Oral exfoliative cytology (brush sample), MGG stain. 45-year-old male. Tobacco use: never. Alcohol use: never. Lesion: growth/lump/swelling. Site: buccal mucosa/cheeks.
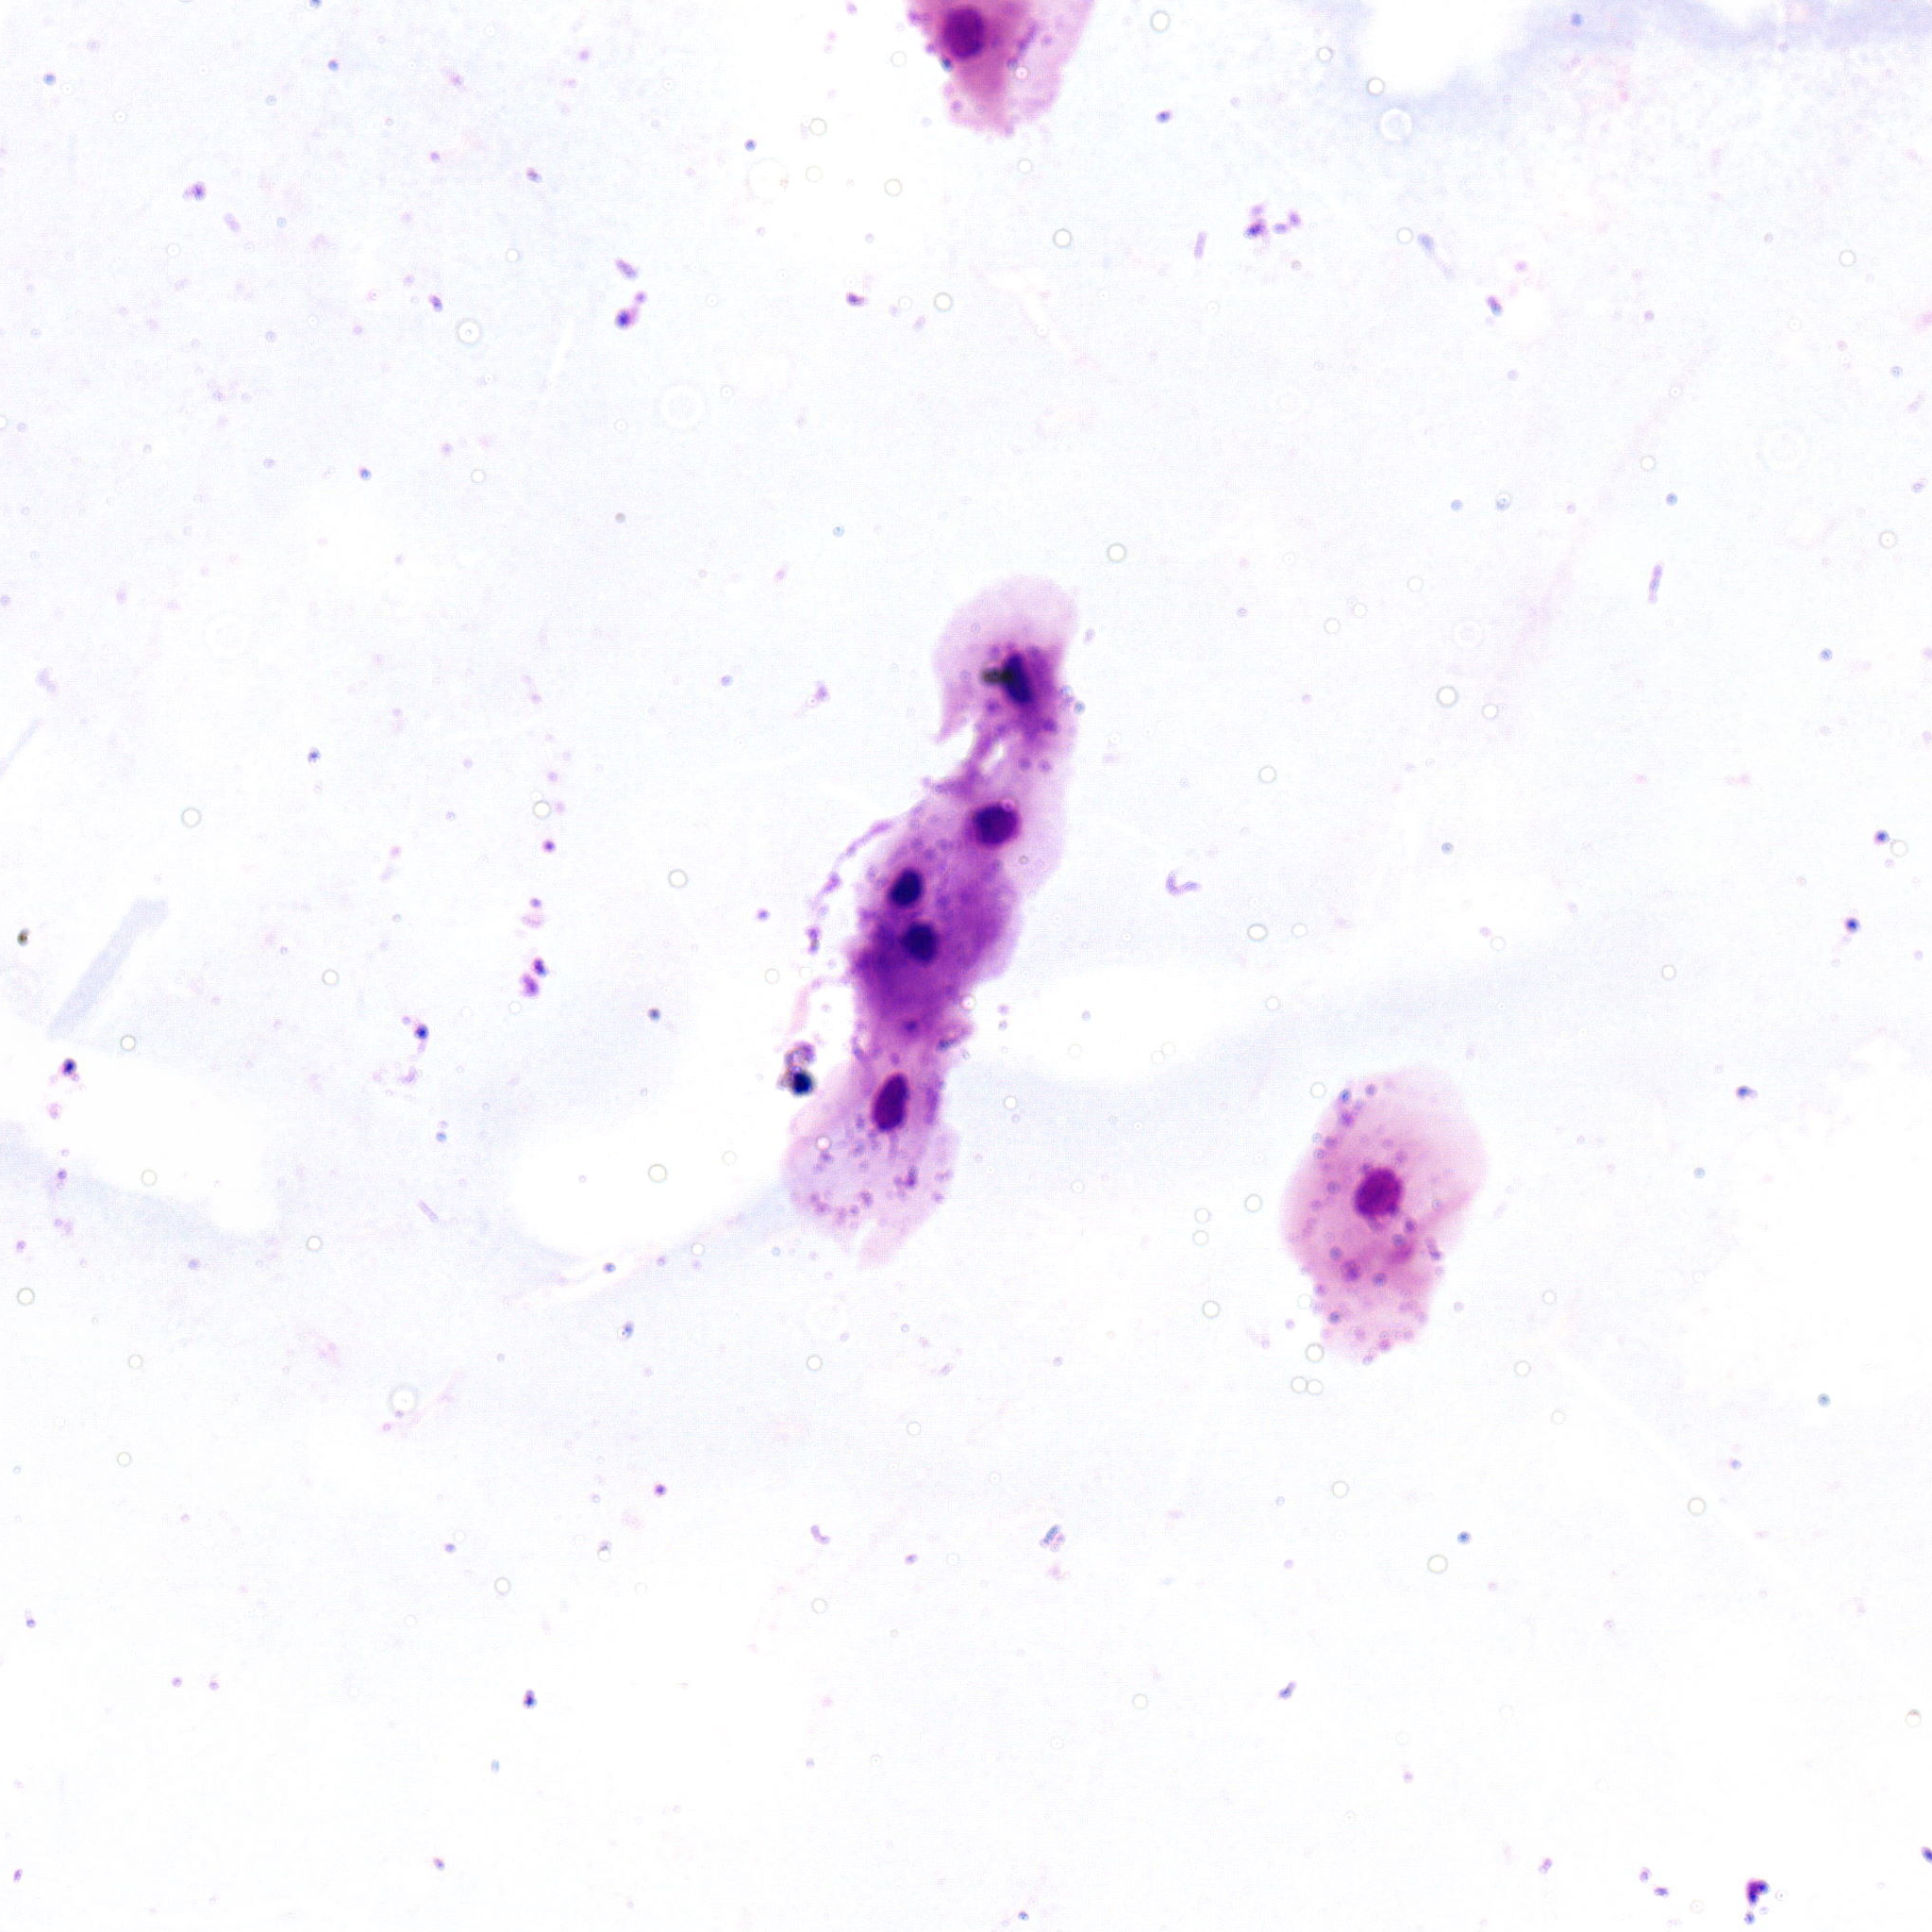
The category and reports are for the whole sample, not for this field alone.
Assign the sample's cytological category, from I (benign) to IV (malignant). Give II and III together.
Category I: benign squamous cells without atypia.
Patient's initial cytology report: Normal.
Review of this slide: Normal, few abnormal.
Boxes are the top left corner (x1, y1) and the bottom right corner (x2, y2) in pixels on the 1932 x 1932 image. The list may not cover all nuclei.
Nuclei: x1=940, y1=4, x2=983, y2=58; x1=1003, y1=658, x2=1031, y2=702; x1=974, y1=806, x2=1019, y2=845; x1=891, y1=870, x2=922, y2=903; x1=903, y1=924, x2=937, y2=959; x1=871, y1=1075, x2=907, y2=1129; x1=1355, y1=1166, x2=1404, y2=1218